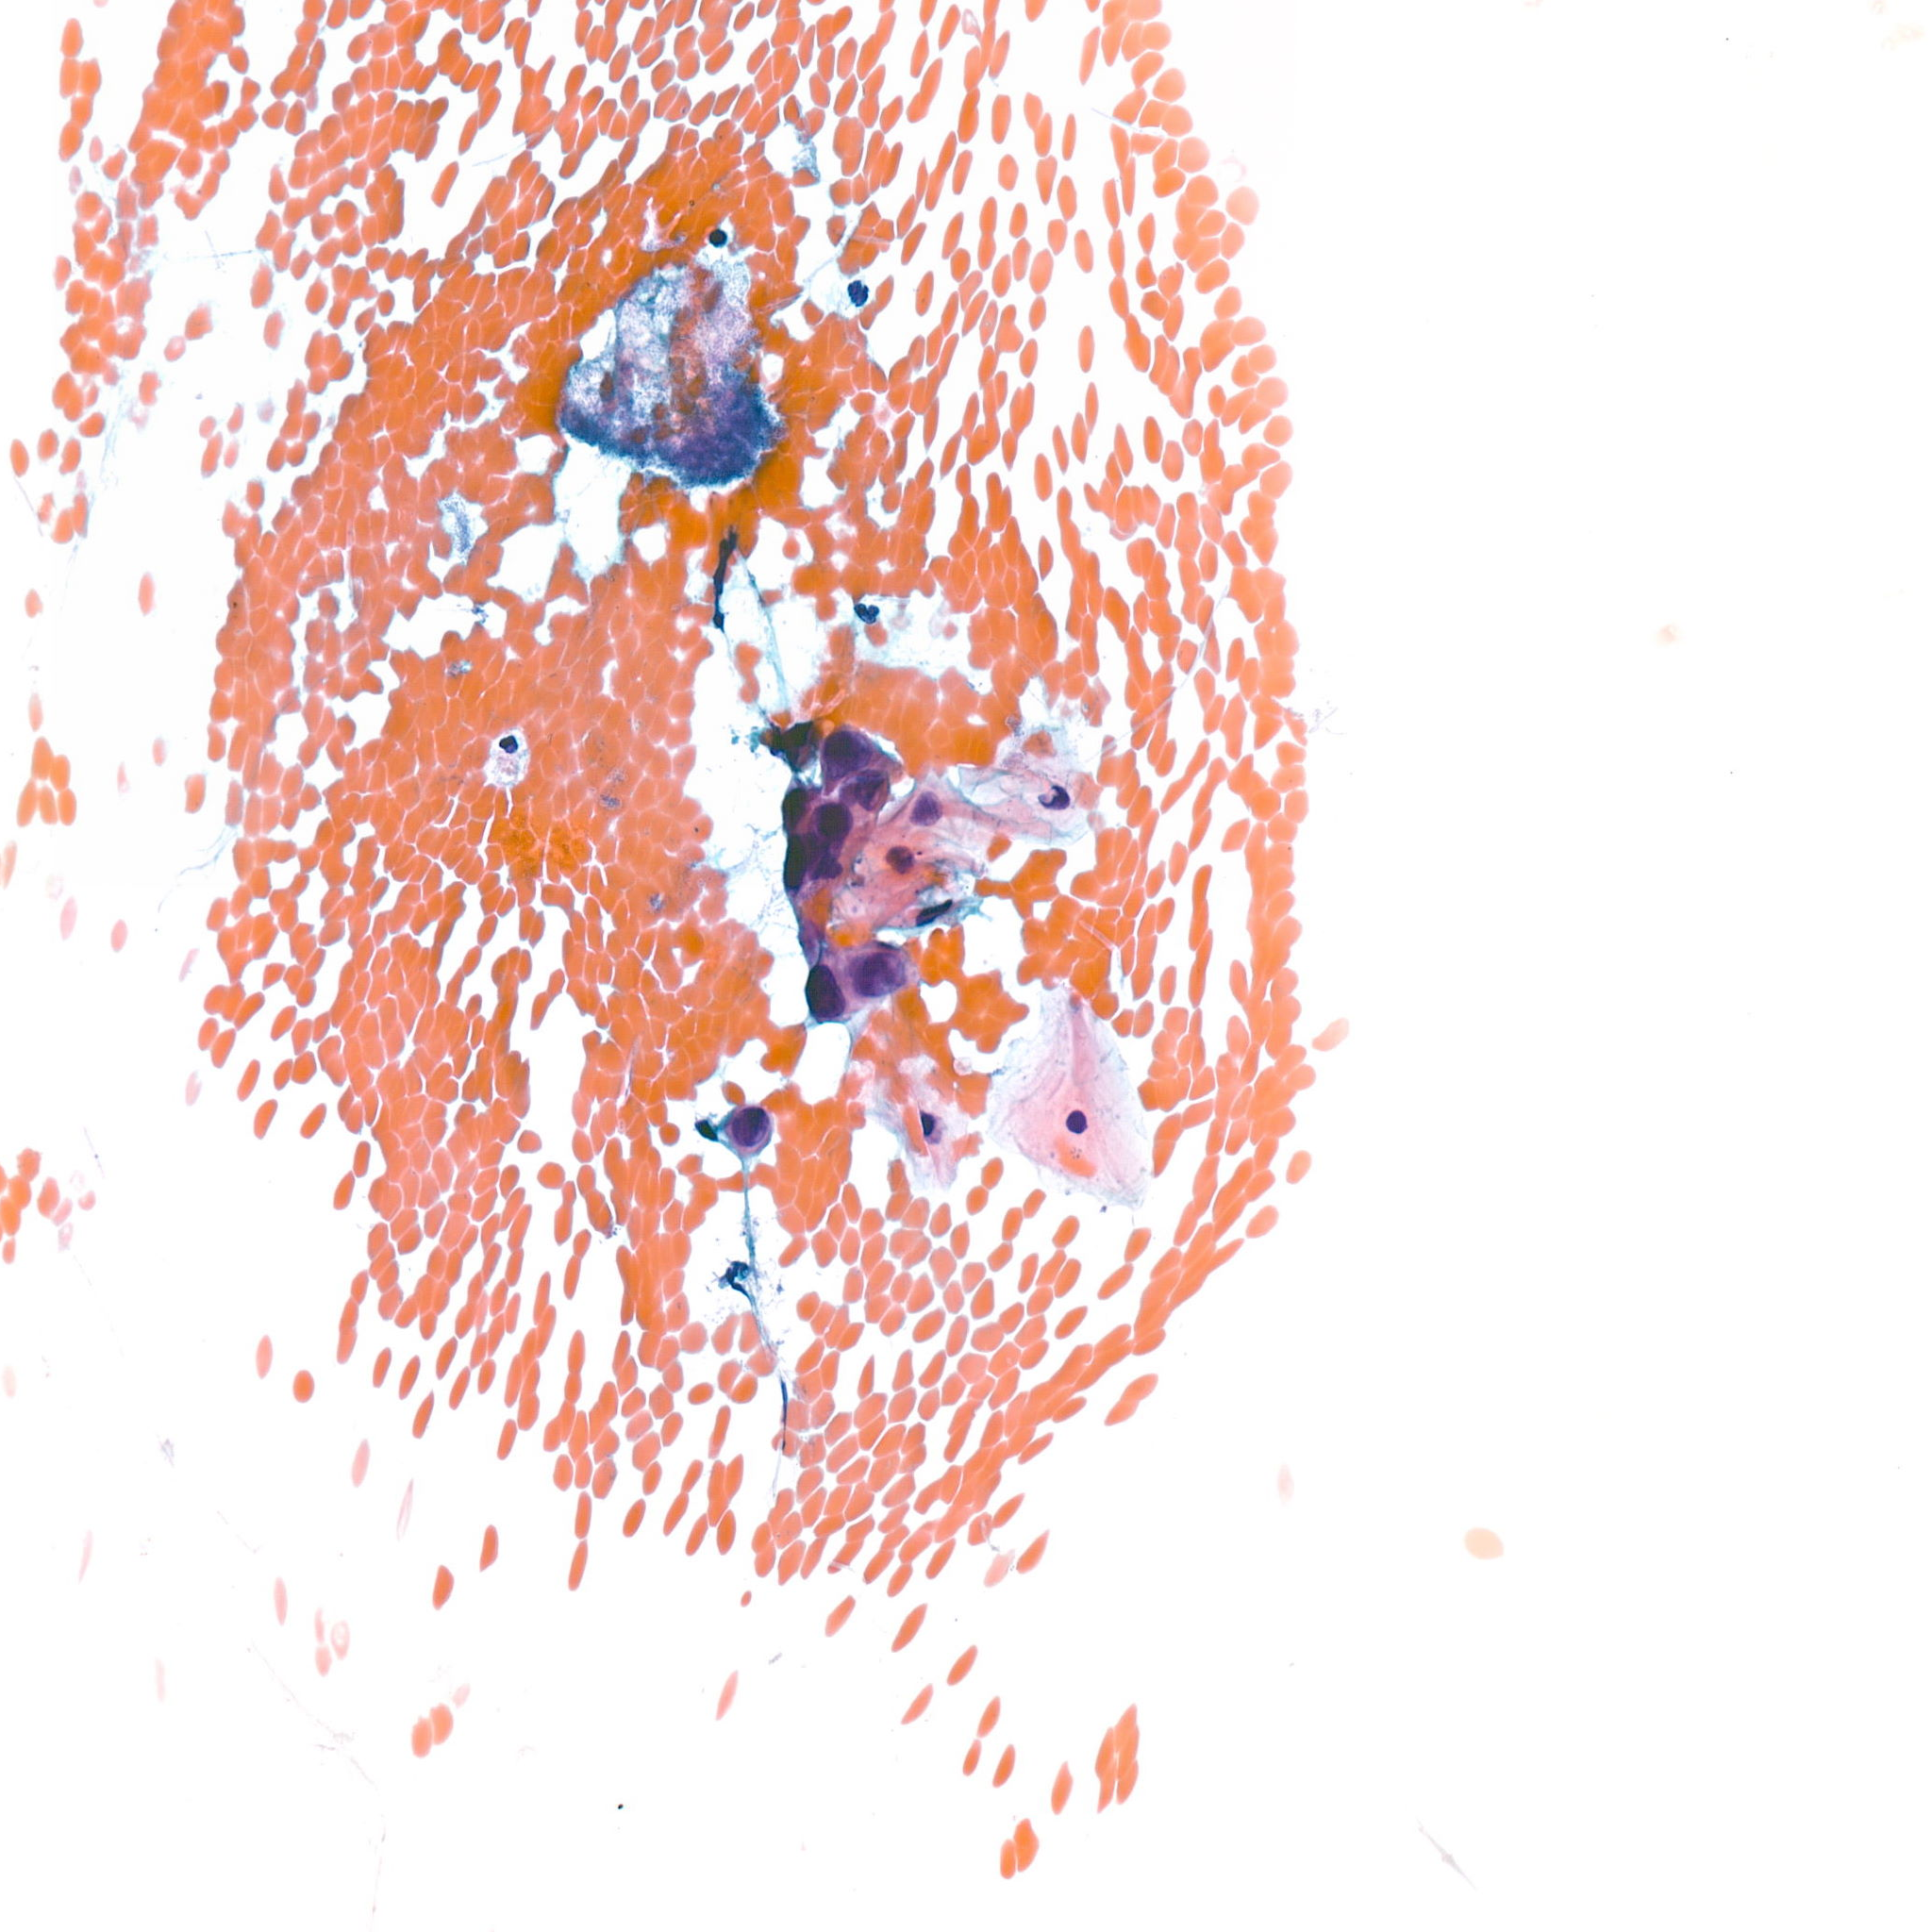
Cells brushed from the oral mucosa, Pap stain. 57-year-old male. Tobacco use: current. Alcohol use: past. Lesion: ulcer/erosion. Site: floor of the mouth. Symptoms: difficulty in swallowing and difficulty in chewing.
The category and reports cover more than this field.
Cytological category of the sample: II or III of IV, mild changes up to atypical or suspicious cells, not definitely malignant.
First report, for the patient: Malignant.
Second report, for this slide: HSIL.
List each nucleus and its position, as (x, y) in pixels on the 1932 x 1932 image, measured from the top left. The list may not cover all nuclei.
Nuclei: (845, 754); (872, 791); (795, 809); (929, 810); (834, 820); (901, 858); (793, 864); (880, 972); (824, 991); (1076, 1123); (749, 1128)